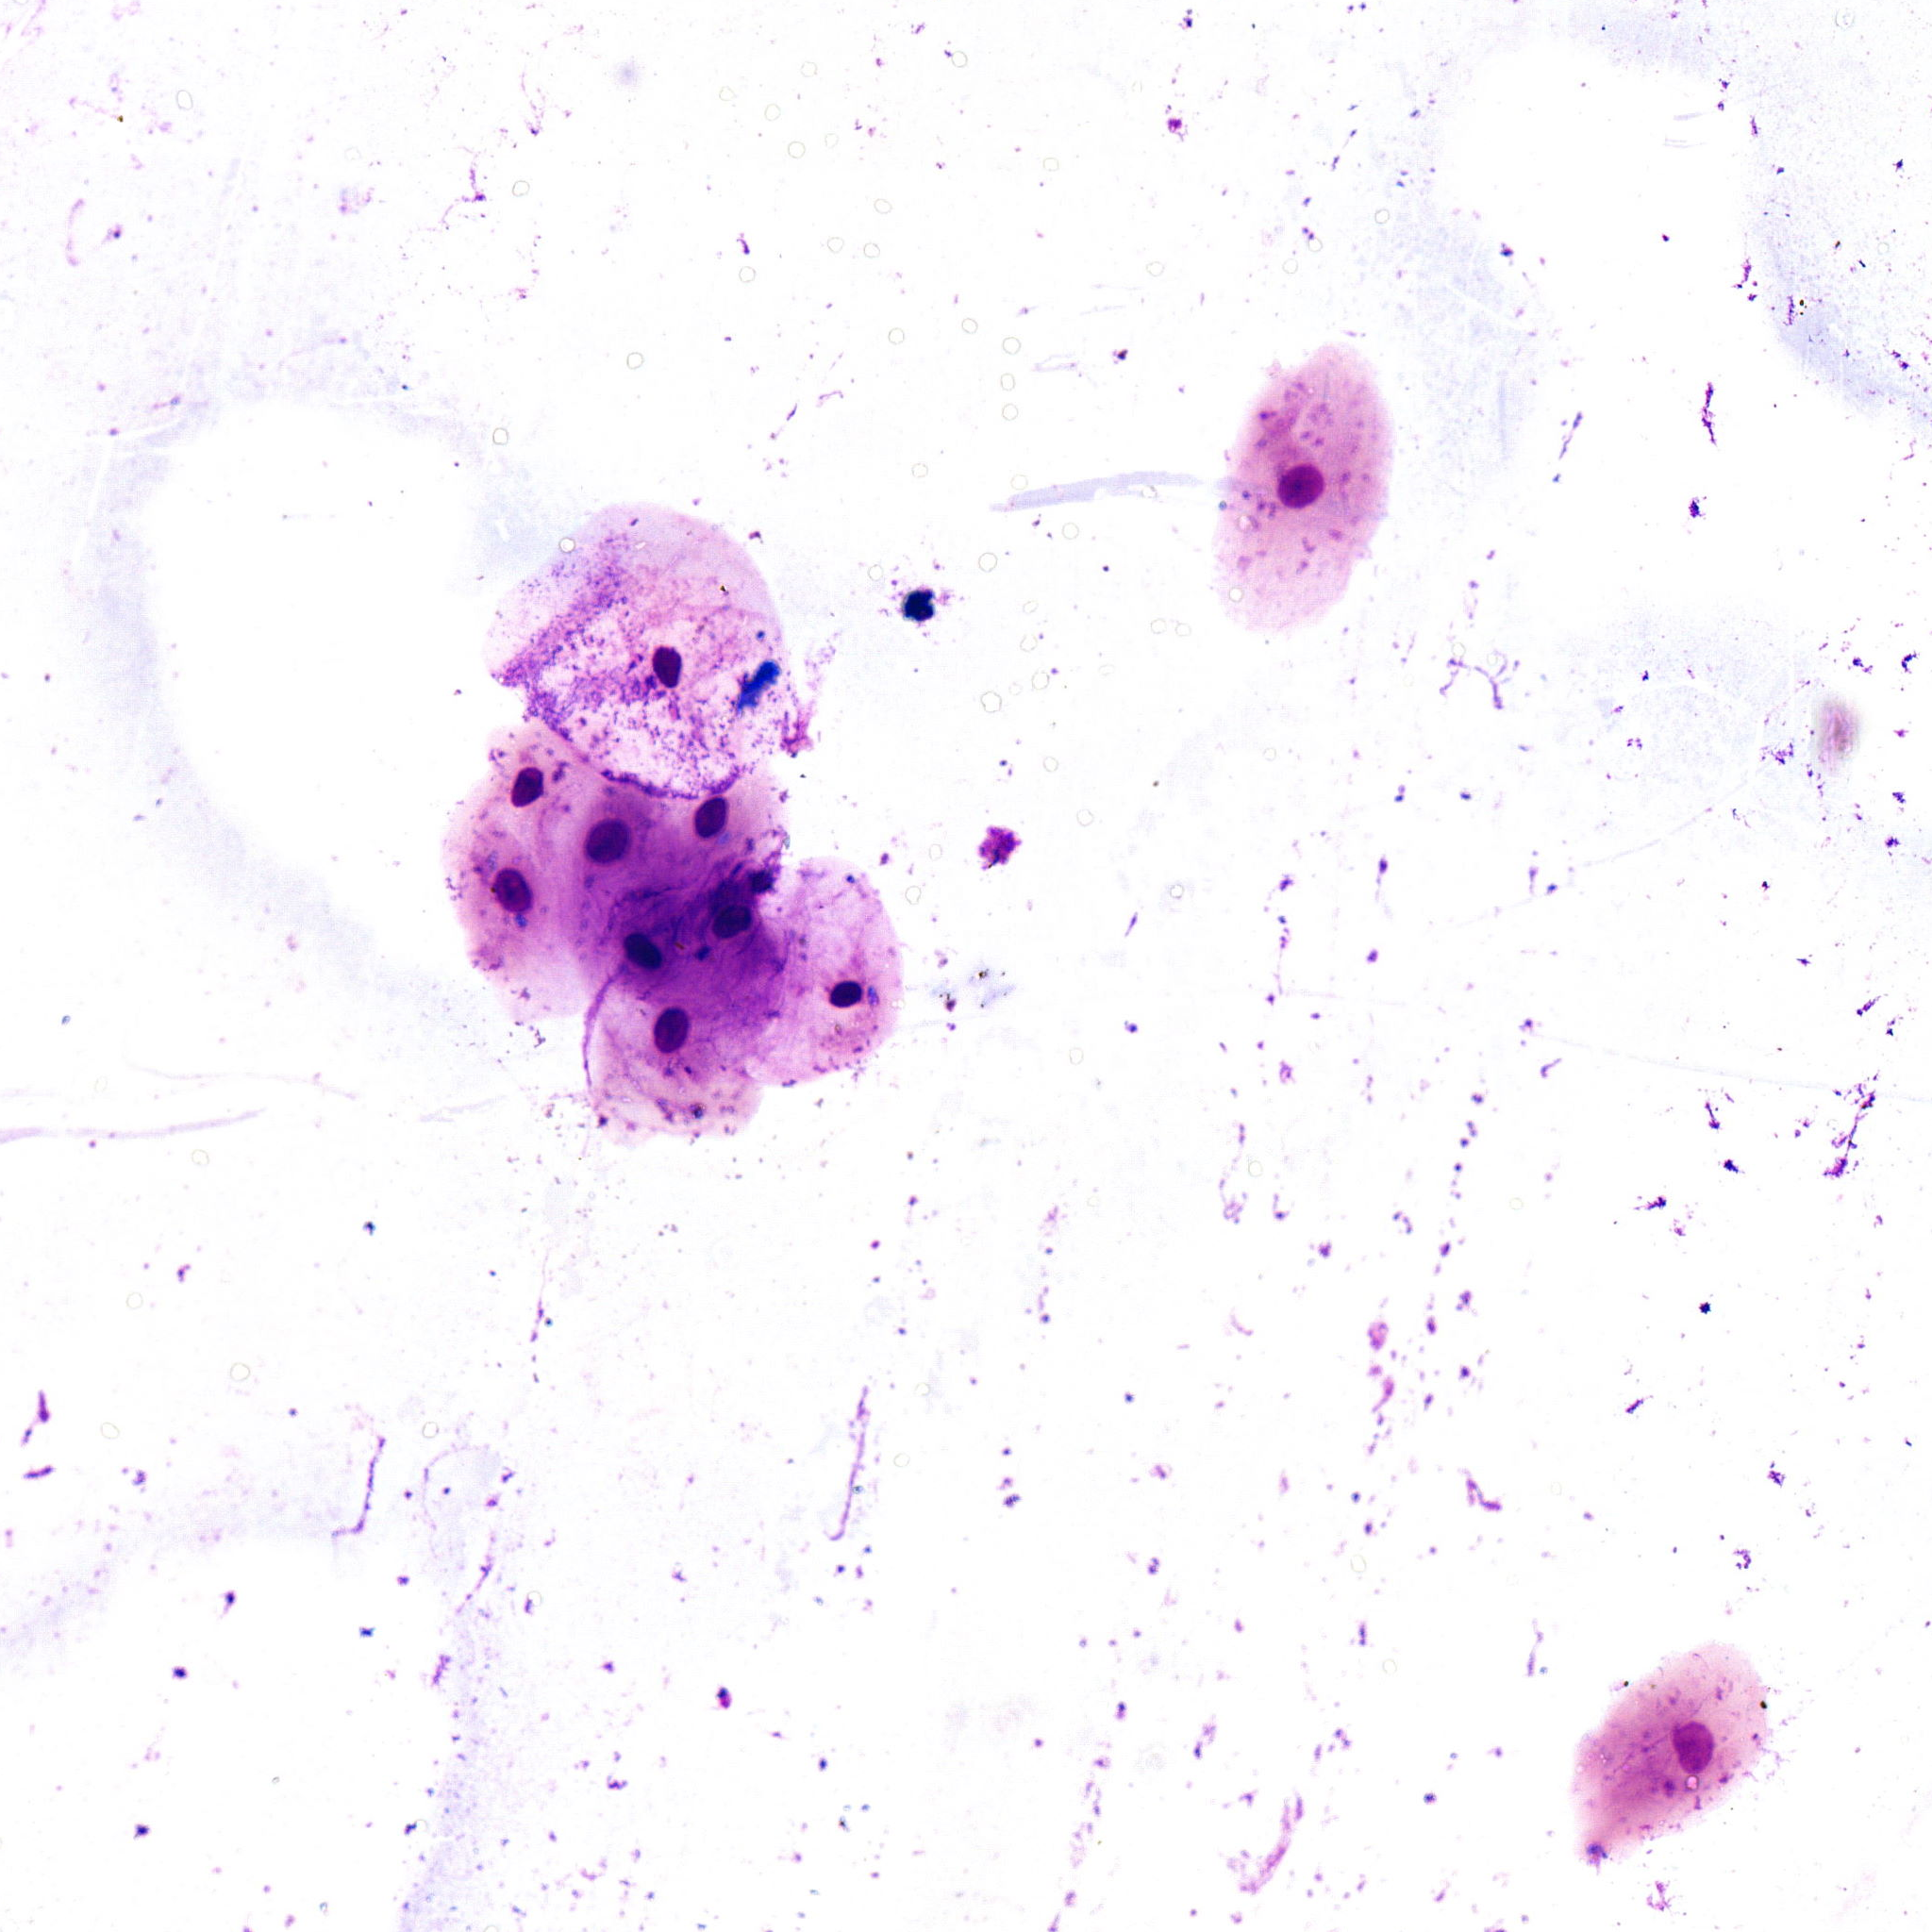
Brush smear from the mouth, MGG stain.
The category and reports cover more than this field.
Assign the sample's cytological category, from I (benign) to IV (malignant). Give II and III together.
Category I: benign squamous cells without atypia.
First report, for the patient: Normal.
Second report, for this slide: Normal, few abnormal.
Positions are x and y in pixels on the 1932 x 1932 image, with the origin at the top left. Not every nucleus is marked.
Nuclei: x=1300, y=485; x=666, y=667; x=528, y=786; x=711, y=816; x=608, y=841; x=512, y=890; x=732, y=922; x=642, y=951; x=846, y=995; x=671, y=1030; x=1693, y=1747